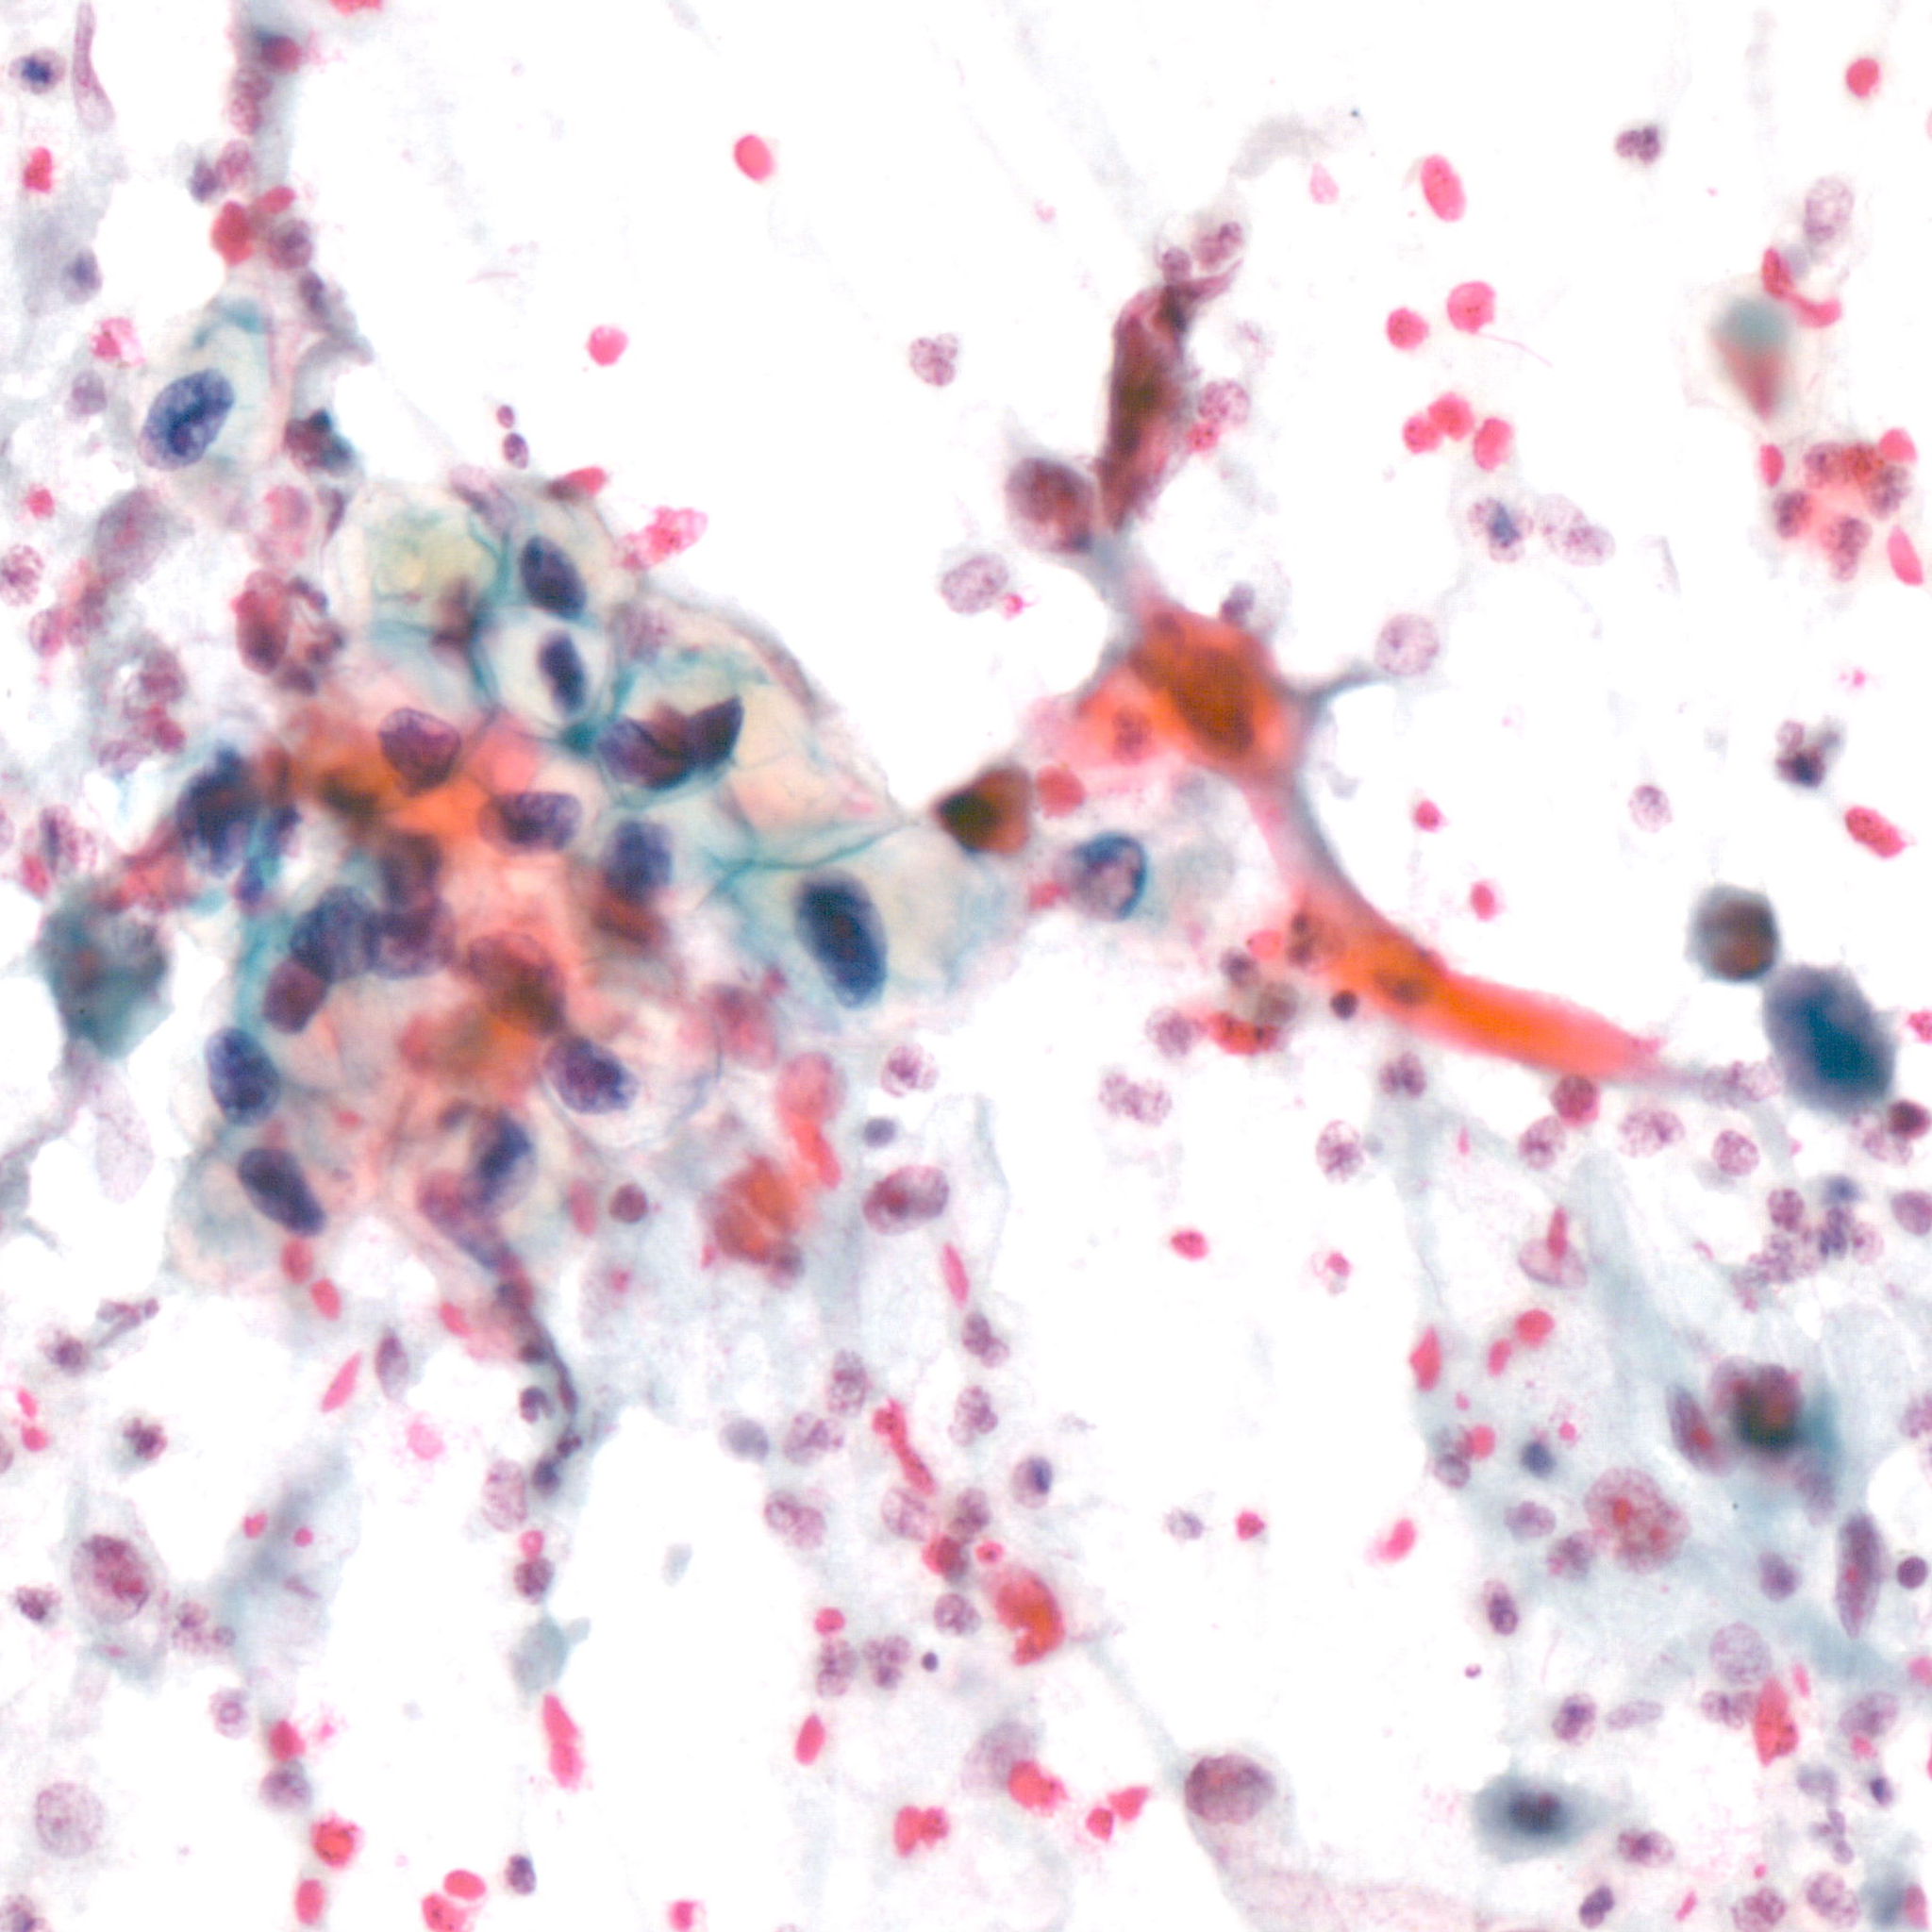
Oral exfoliative cytology (brush sample), Papanicolaou stain.
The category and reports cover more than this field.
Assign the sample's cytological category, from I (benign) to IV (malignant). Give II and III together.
Category IV: malignant cells.
Patient's initial cytology report: Squamous cell carcinoma.
Review of this slide: Cell scant, binucleation, crumpled chromatin visible; SCC.
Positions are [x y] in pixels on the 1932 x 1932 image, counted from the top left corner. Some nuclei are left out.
Nuclei: [185 418]; [1050 503]; [418 747]; [215 815]; [530 823]; [1099 878]; [335 932]; [418 938]; [844 941]; [518 984]; [241 1076]; [592 1077]; [497 1166]; [907 1200]; [1635 1522]; [1859 1579]; [111 1580]; [1740 1652]; [1231 1789]; [69 1821]